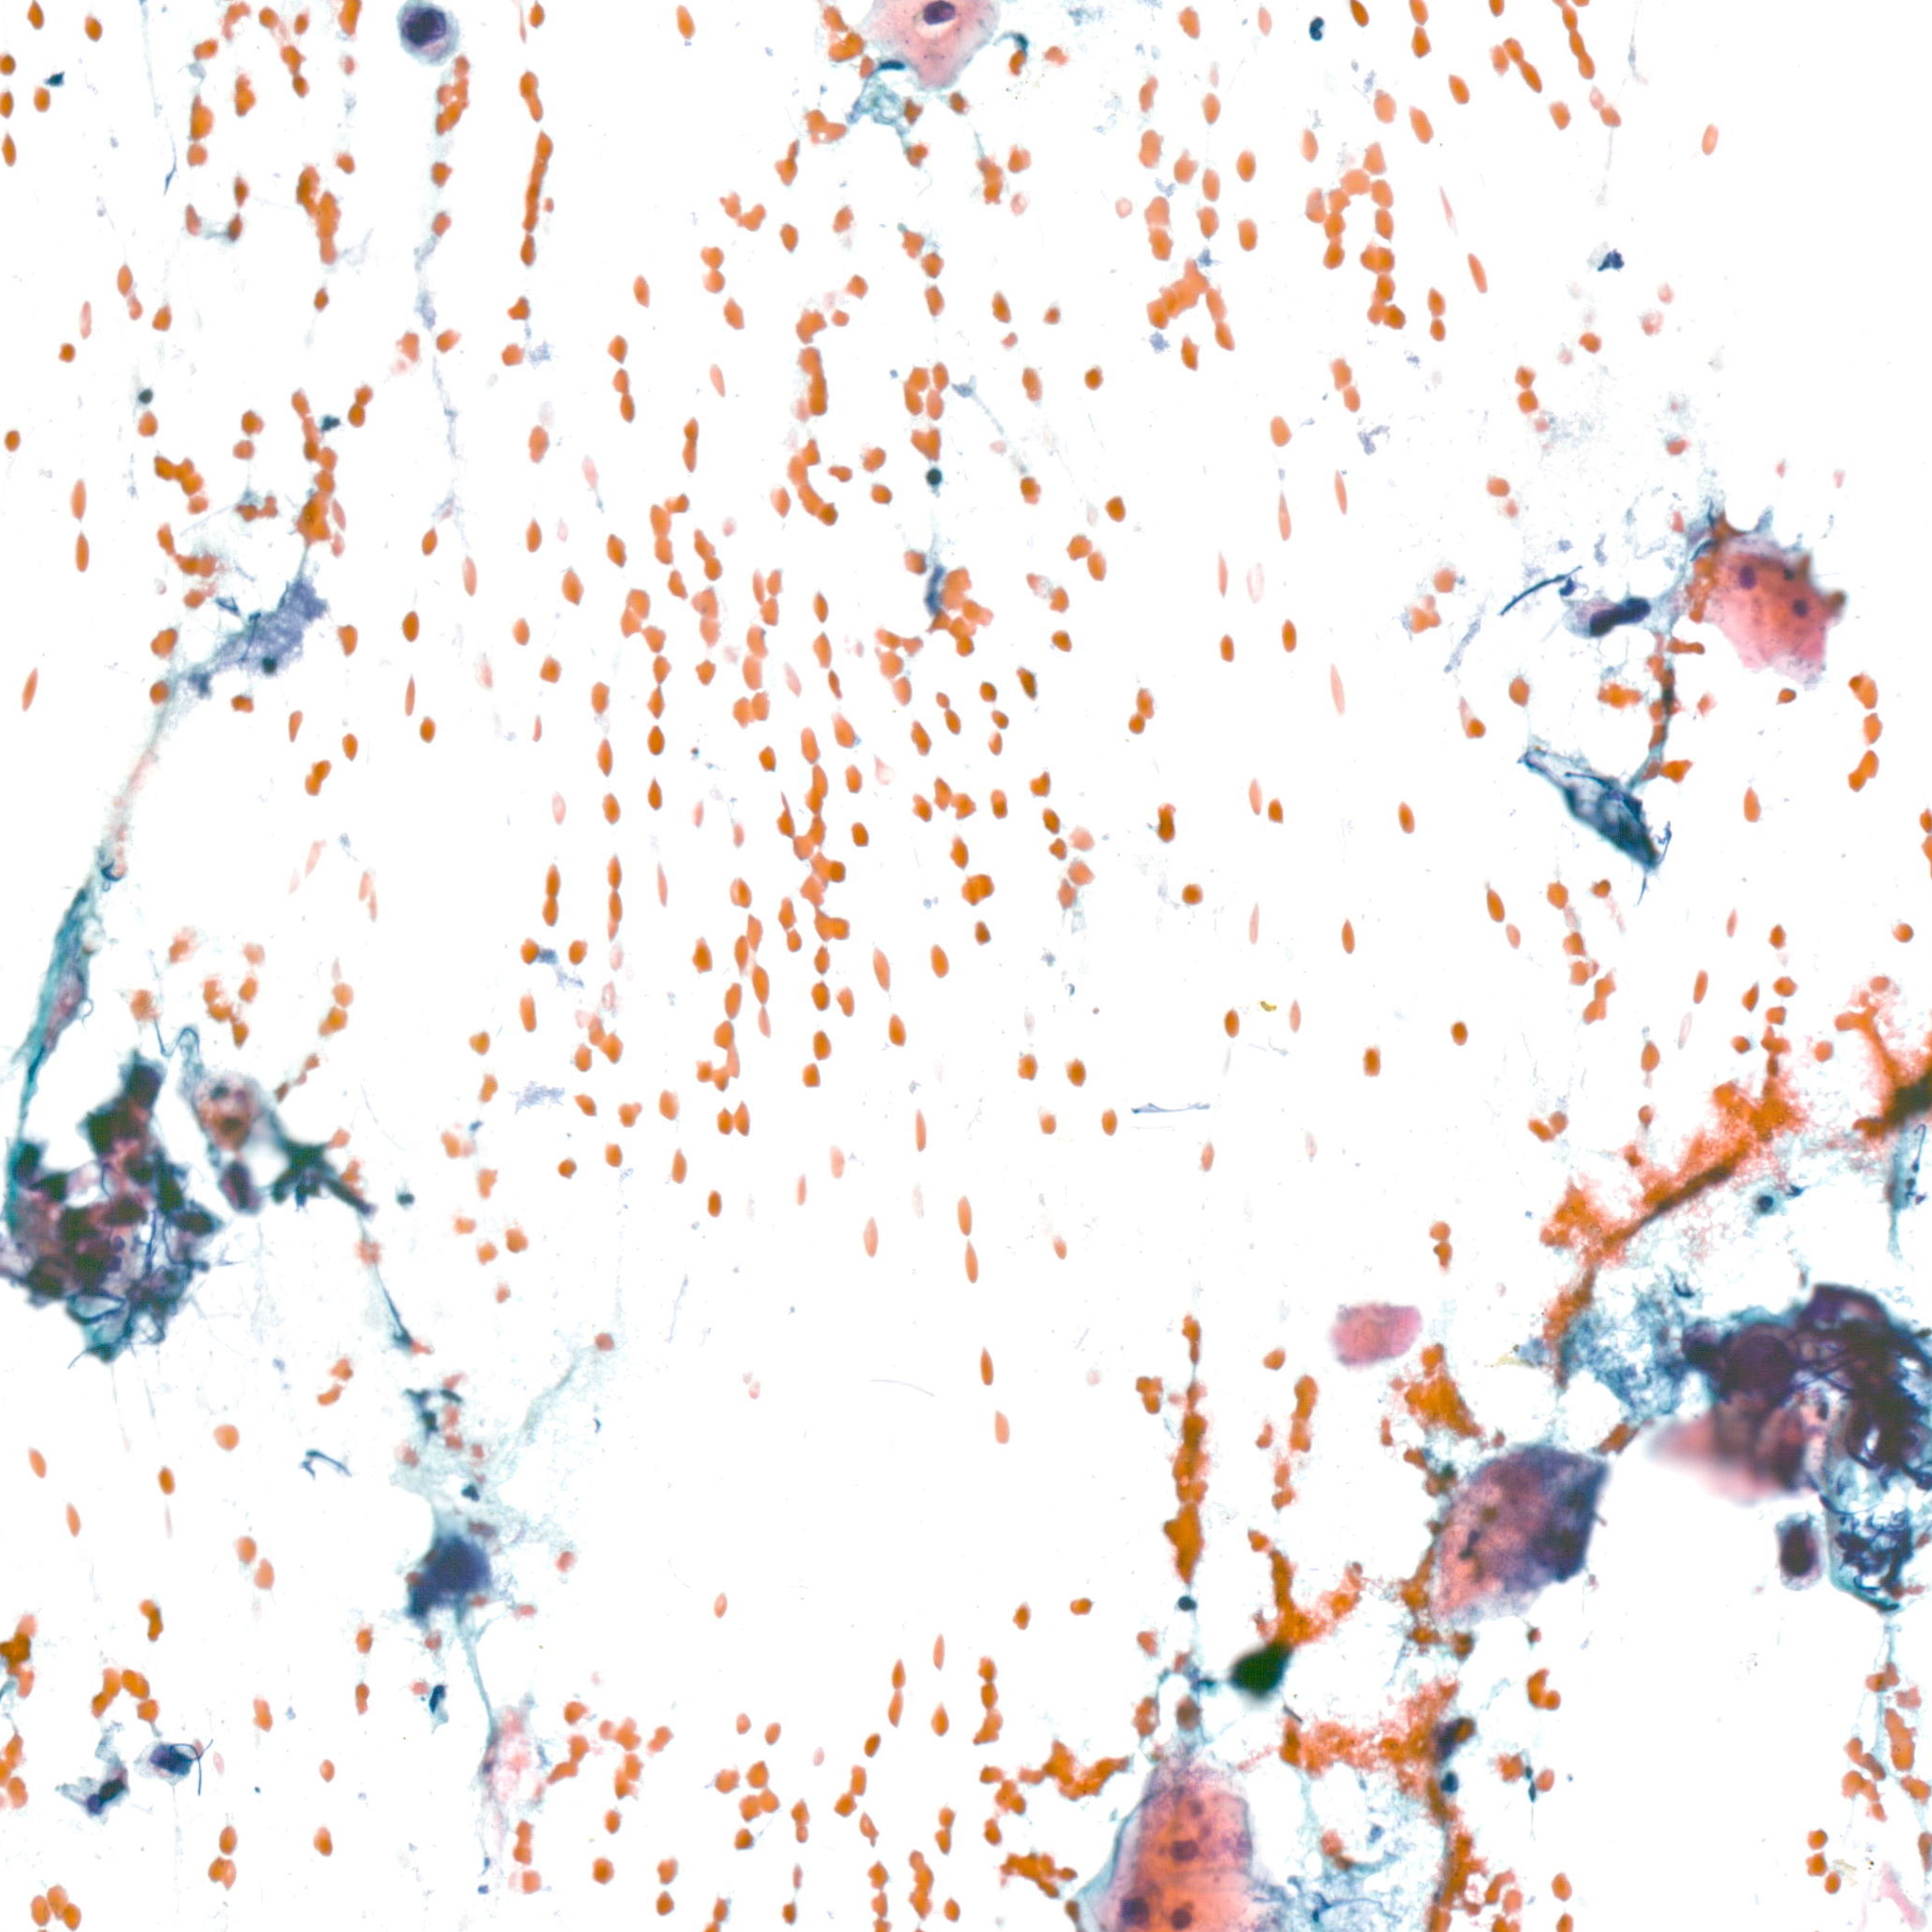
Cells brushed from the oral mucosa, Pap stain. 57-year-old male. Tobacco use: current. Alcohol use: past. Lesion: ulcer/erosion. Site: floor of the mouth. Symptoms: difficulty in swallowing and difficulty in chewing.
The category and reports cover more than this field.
Sample category II or III (scale I to IV): changes from mild to suspicious, short of a definite malignant diagnosis.
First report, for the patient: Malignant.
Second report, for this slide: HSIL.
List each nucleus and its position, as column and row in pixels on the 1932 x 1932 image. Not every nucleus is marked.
Nuclei: column 939, row 13; column 144, row 1087; column 140, row 1168; column 169, row 1195; column 126, row 1213; column 191, row 1224; column 78, row 1227; column 91, row 1264; column 46, row 1284; column 1184, row 1850; column 1182, row 1919